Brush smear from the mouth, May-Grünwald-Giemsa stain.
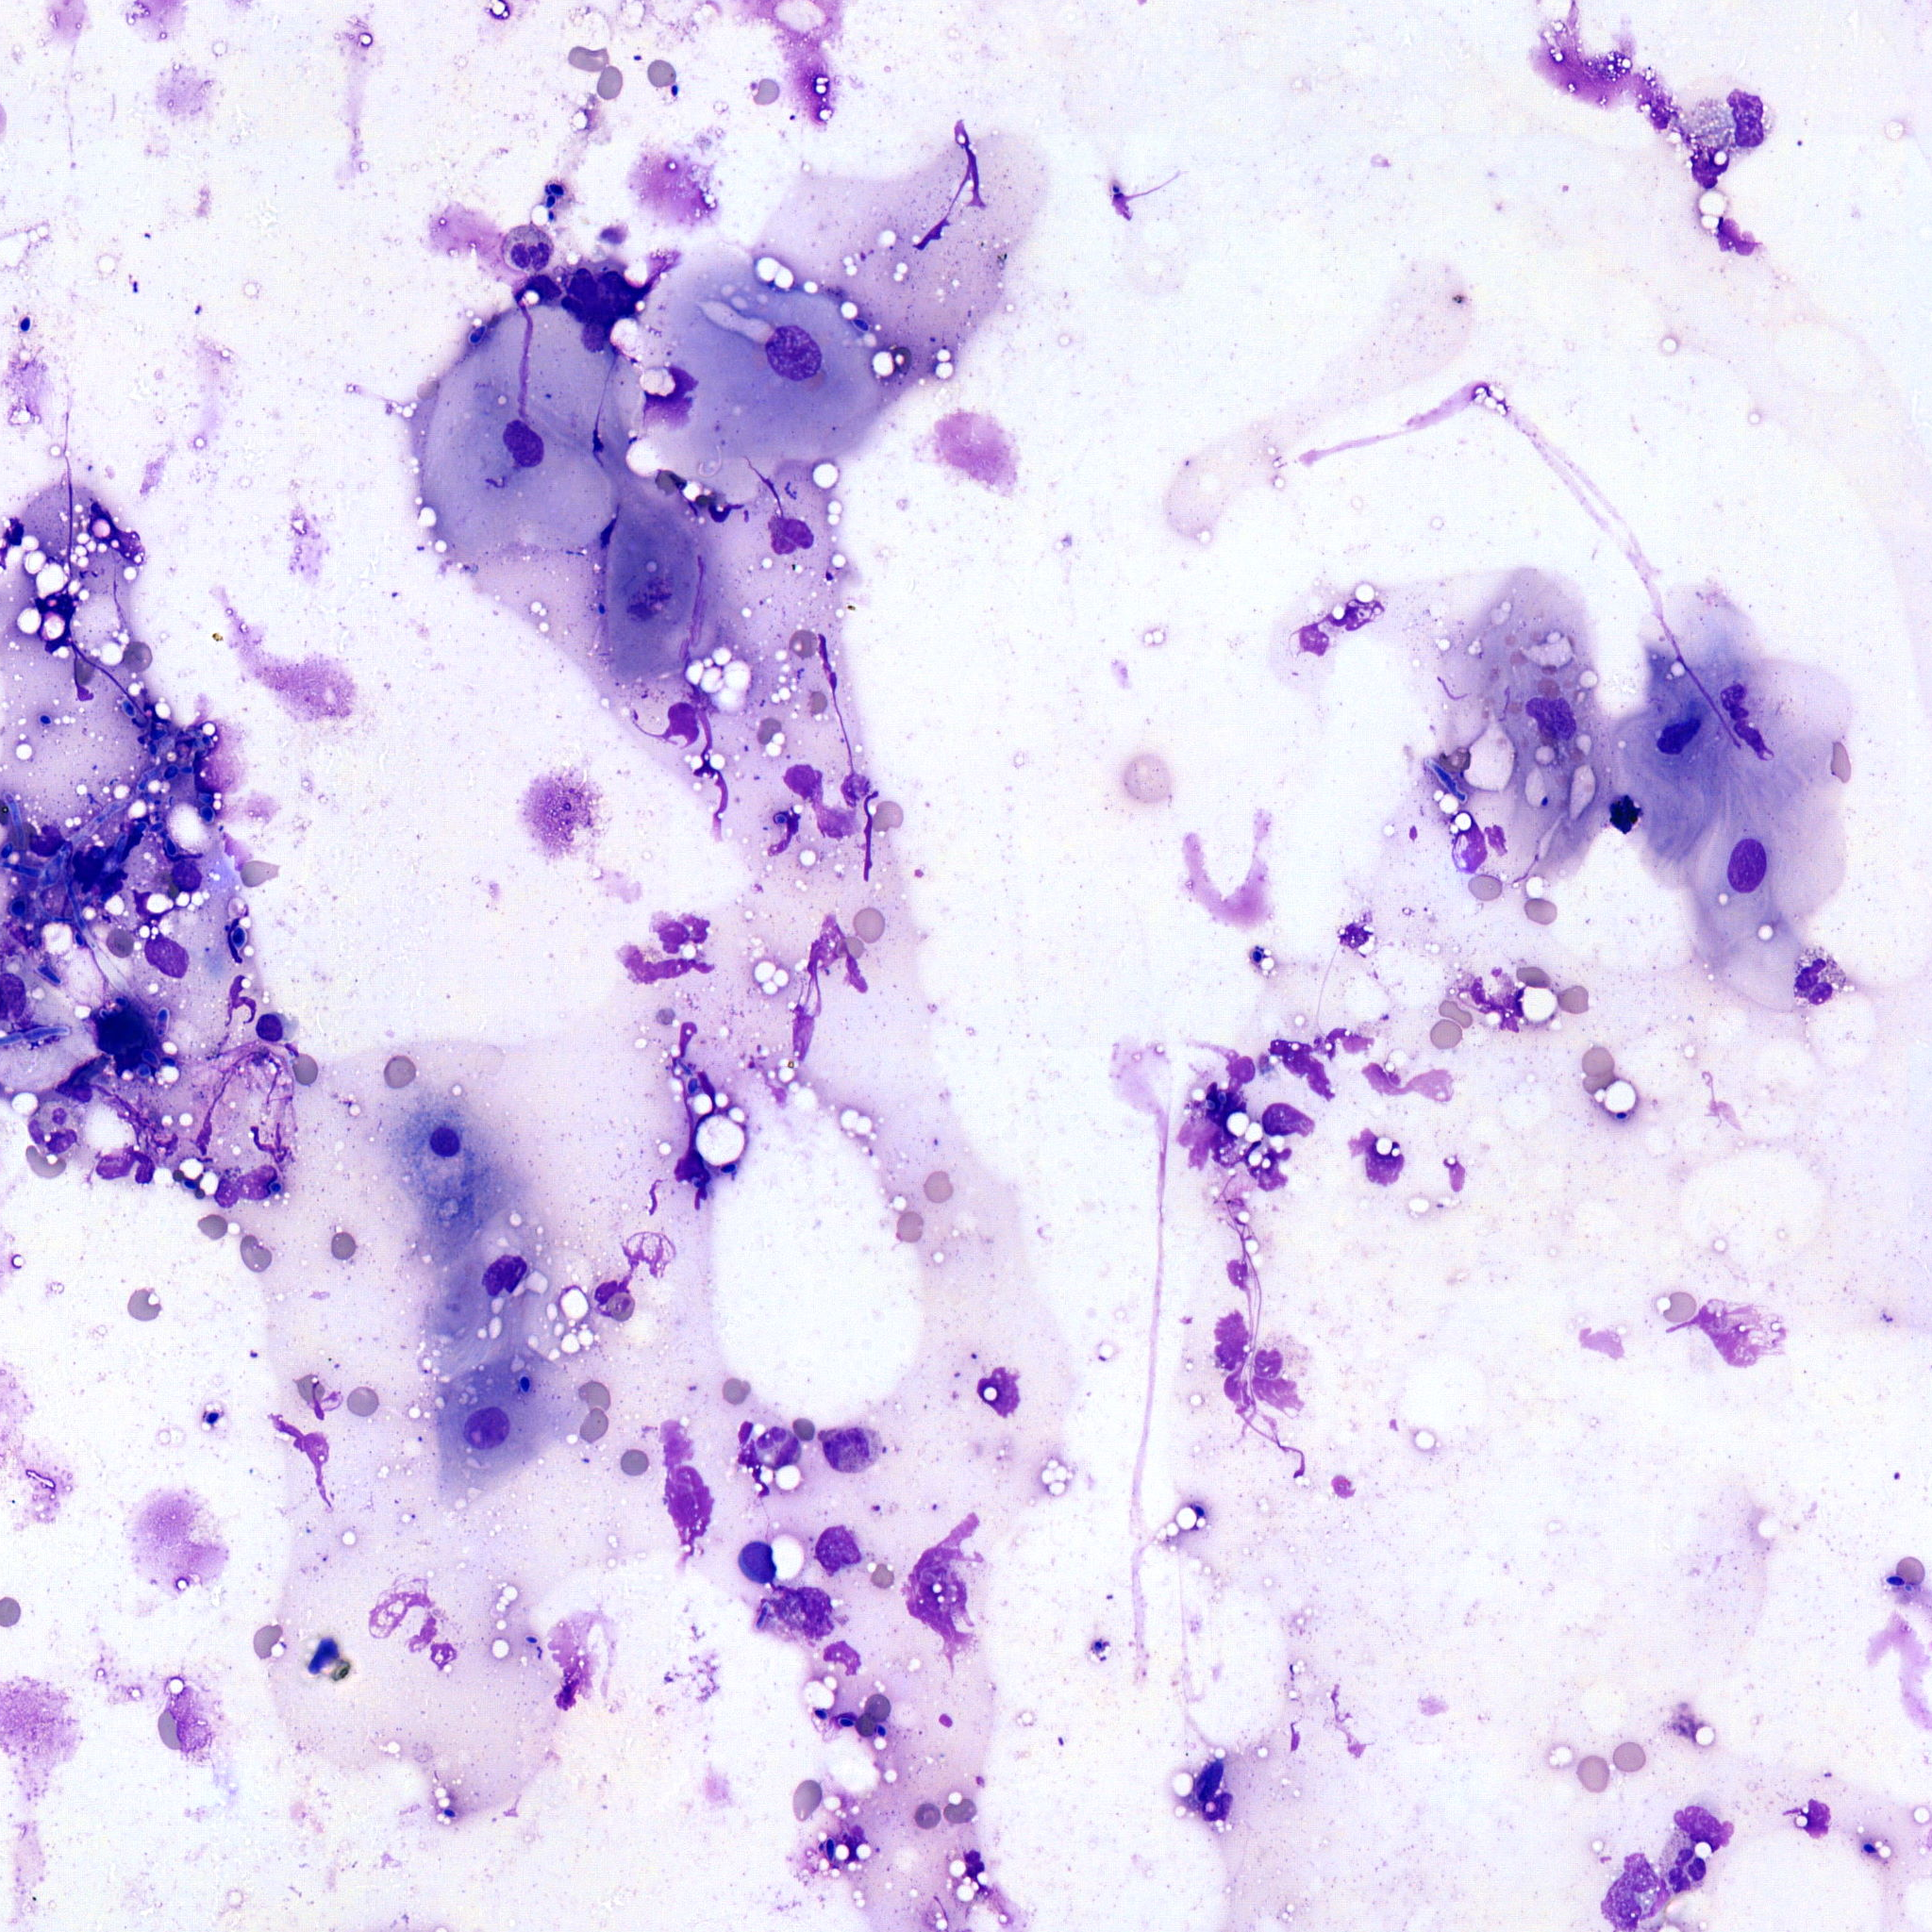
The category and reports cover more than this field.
Sample category II or III (scale I to IV): changes from mild to suspicious, short of a definite malignant diagnosis.
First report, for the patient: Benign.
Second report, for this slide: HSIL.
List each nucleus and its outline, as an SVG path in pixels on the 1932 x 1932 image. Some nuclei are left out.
Nucleus at d="M764 342L768 361L780 375L791 380L800 381L810 378L820 372L822 361L821 350L816 341L804 329L796 325L778 326L774 329L771 336Z"
Nucleus at d="M503 431V441L516 467H531L541 462L544 452L542 440L540 434L525 421L519 419L511 420L508 422Z"
Nucleus at d="M1656 741L1657 747L1660 752L1671 755L1677 754L1699 730L1701 719L1691 716L1672 722L1664 726Z"
Nucleus at d="M1726 870V878L1733 890L1740 892L1754 891L1763 879L1767 870V855L1762 843L1756 839L1747 837L1739 841L1731 851Z"
Nucleus at d="M175 870V883L177 887L187 891H195L199 888L200 875L196 870L186 865H180Z"
Nucleus at d="M148 941L146 958L161 972L170 976L176 977H182L185 974L188 966V956L184 949L176 942L164 936L157 935Z"
Nucleus at d="M429 1140L430 1148L441 1158L452 1157L458 1153L461 1147L458 1135L449 1127H438Z"
Nucleus at d="M463 1426V1437L469 1446L474 1450L485 1451L502 1443L507 1439L510 1430L508 1415L500 1407L494 1406L481 1407L472 1412L467 1417Z"
Nucleus at d="M740 1557L741 1570L754 1581L771 1582L778 1575V1569L772 1557V1548L767 1543H750L743 1548Z"
Nucleus at d="M1197 1778V1790L1200 1796L1205 1800L1212 1799L1223 1777L1224 1763L1214 1760Z"
Nucleus at d="M1205 1805L1202 1818L1205 1821H1217L1223 1818L1231 1808L1232 1795L1230 1793L1218 1794L1214 1800Z"